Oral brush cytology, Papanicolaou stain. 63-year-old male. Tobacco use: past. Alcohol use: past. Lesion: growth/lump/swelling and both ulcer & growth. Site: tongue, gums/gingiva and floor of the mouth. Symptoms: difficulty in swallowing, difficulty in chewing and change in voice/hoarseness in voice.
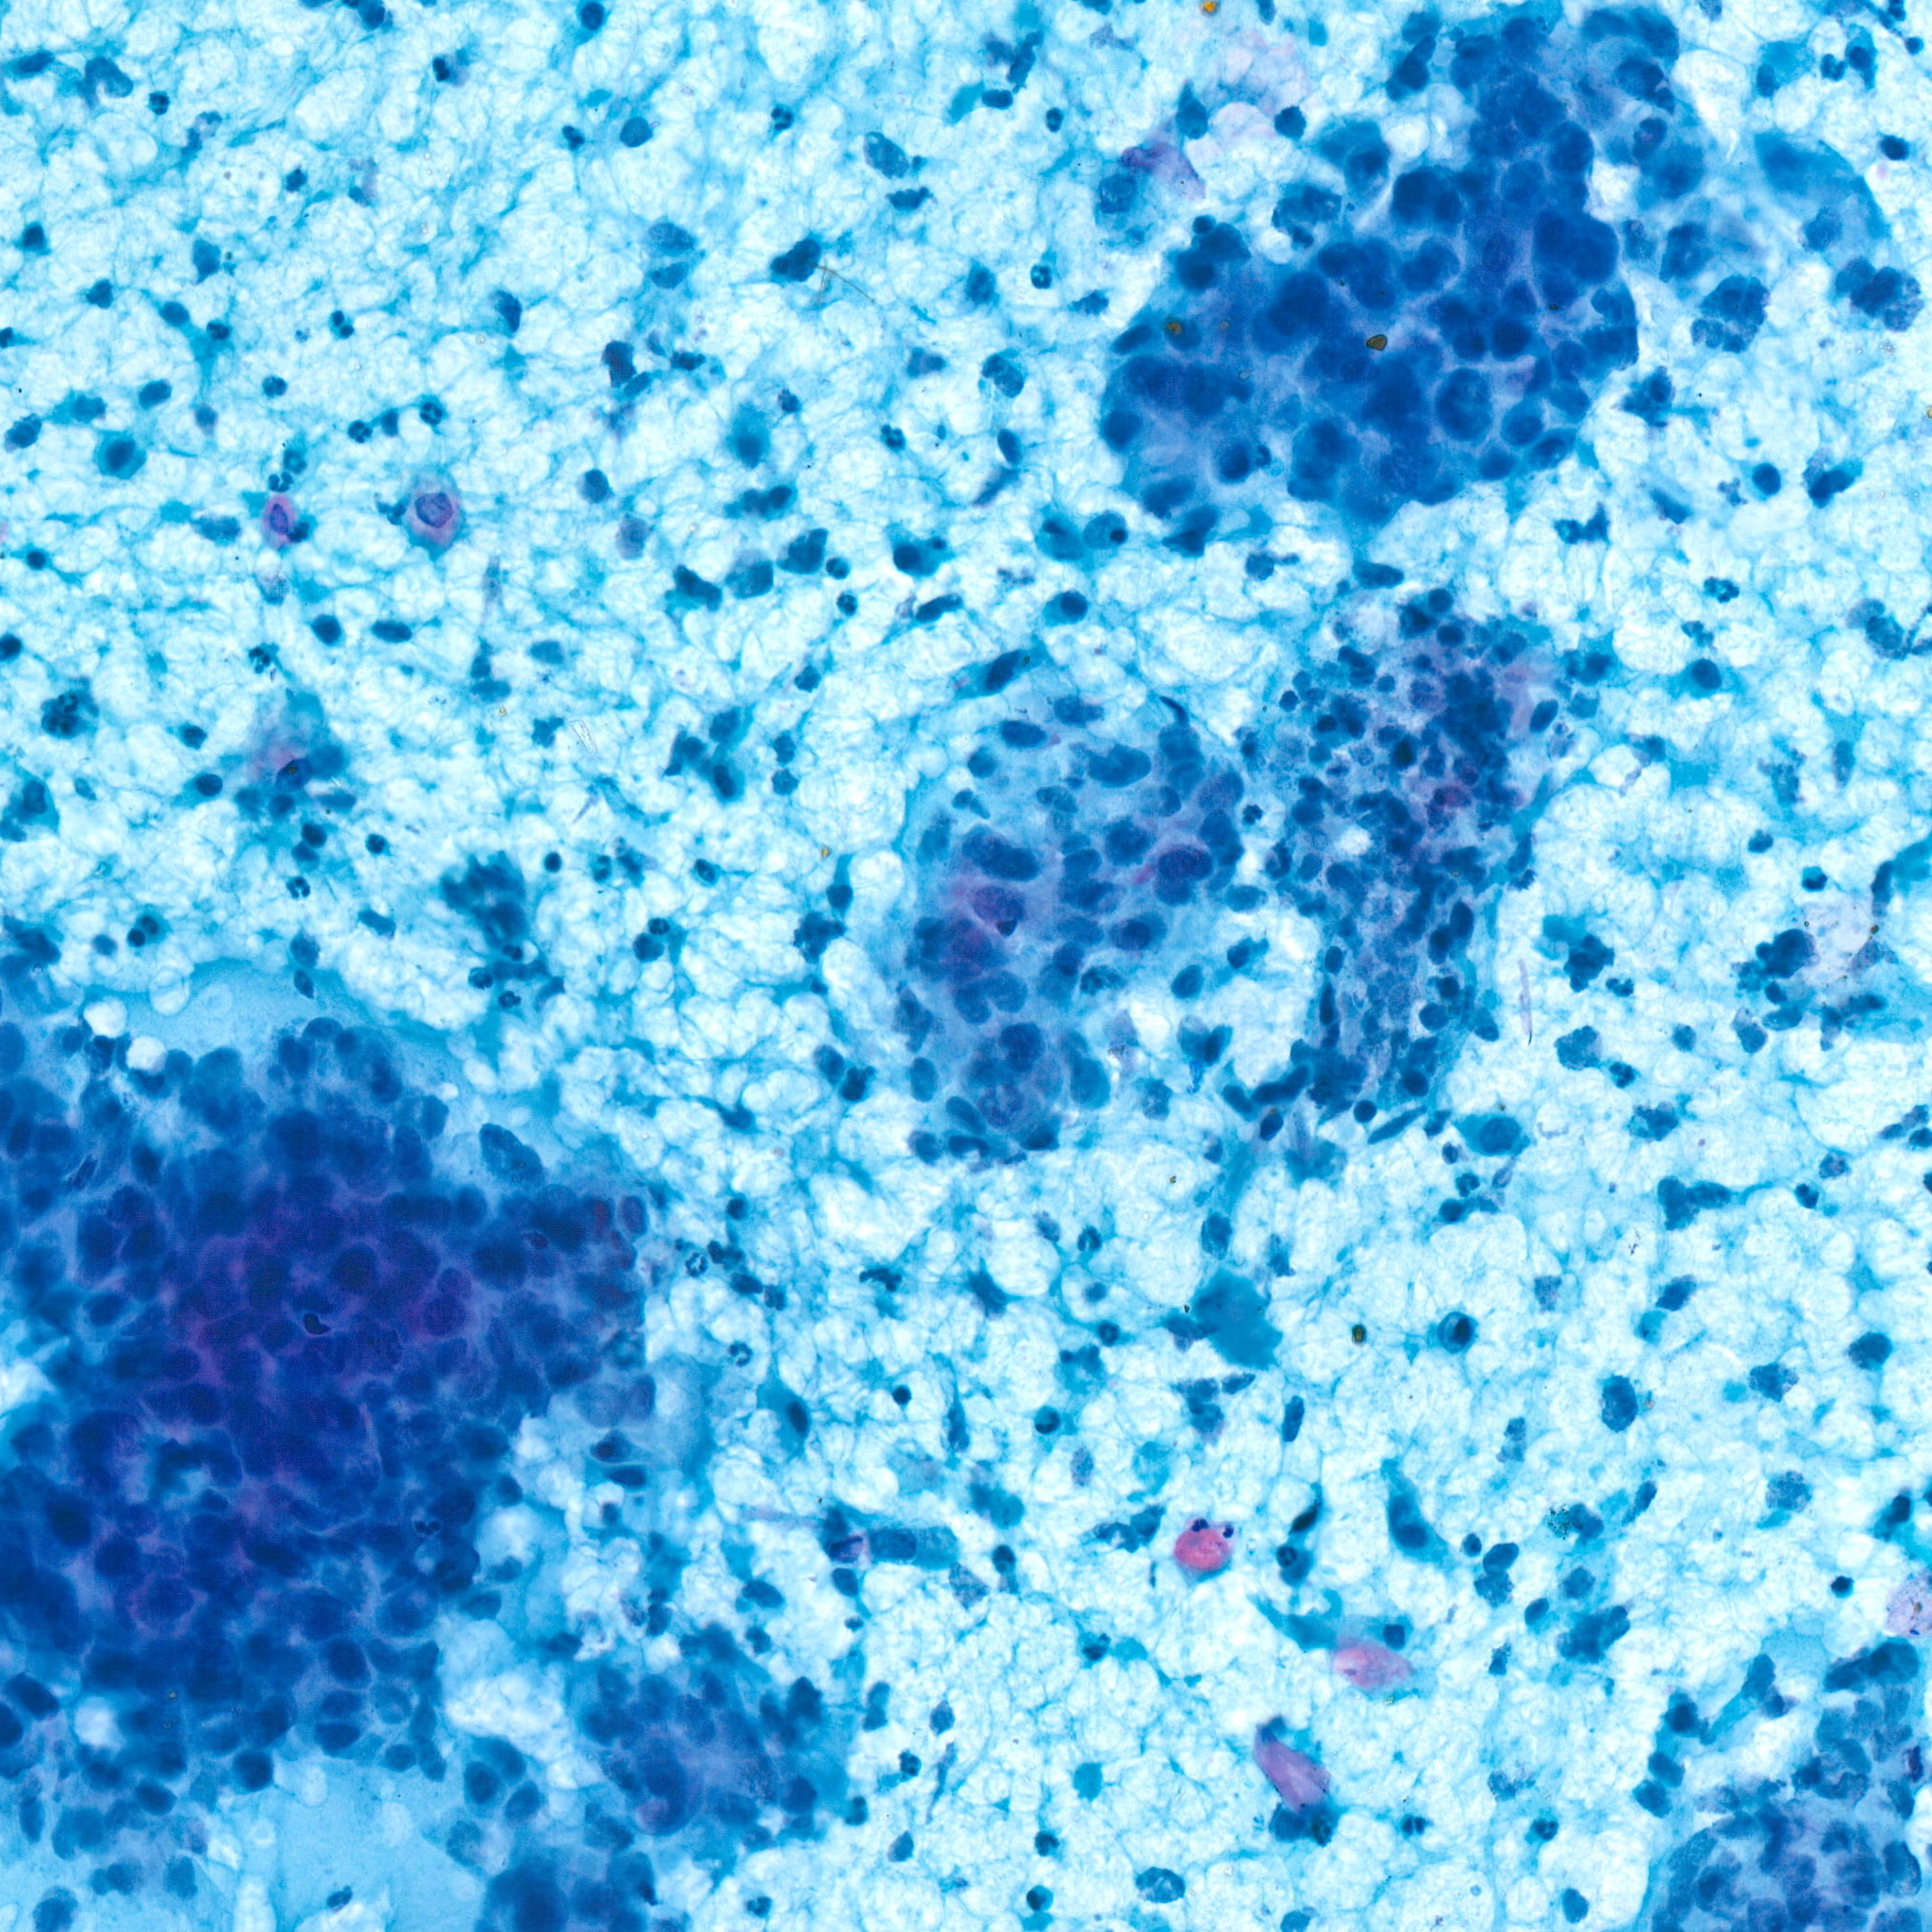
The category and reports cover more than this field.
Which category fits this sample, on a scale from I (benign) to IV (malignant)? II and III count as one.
Category IV: malignant cells.
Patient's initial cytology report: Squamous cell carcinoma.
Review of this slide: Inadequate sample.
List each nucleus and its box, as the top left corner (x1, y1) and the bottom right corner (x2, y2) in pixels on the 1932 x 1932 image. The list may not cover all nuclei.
Nuclei: x1=1513, y1=89, x2=1562, y2=135; x1=1554, y1=124, x2=1590, y2=175; x1=1502, y1=162, x2=1542, y2=203; x1=1393, y1=171, x2=1460, y2=233; x1=1194, y1=225, x2=1249, y2=259; x1=1540, y1=210, x2=1618, y2=286; x1=1404, y1=241, x2=1456, y2=292; x1=1175, y1=255, x2=1213, y2=292; x1=1347, y1=272, x2=1395, y2=308; x1=1283, y1=275, x2=1328, y2=321; x1=1255, y1=305, x2=1291, y2=351; x1=1492, y1=318, x2=1531, y2=363; x1=1129, y1=358, x2=1171, y2=401; x1=1184, y1=367, x2=1253, y2=415; x1=1440, y1=371, x2=1491, y2=444; x1=1502, y1=404, x2=1543, y2=445; x1=1107, y1=411, x2=1141, y2=449; x1=1292, y1=422, x2=1342, y2=478; x1=1428, y1=589, x2=1453, y2=610; x1=1435, y1=627, x2=1465, y2=644; x1=1340, y1=648, x2=1374, y2=687; x1=1055, y1=697, x2=1107, y2=726; x1=1532, y1=699, x2=1557, y2=734; x1=1317, y1=715, x2=1336, y2=732; x1=1345, y1=719, x2=1368, y2=740; x1=1002, y1=721, x2=1044, y2=745; x1=1160, y1=725, x2=1201, y2=758; x1=1392, y1=735, x2=1417, y2=769; x1=1089, y1=744, x2=1149, y2=787; x1=1167, y1=765, x2=1203, y2=798; x1=1199, y1=774, x2=1243, y2=808; x1=1435, y1=787, x2=1471, y2=808; x1=1291, y1=775, x2=1323, y2=825; x1=1202, y1=809, x2=1242, y2=864; x1=1105, y1=822, x2=1150, y2=867; x1=967, y1=833, x2=1037, y2=883; x1=1062, y1=846, x2=1102, y2=882; x1=1159, y1=846, x2=1211, y2=882; x1=1297, y1=853, x2=1322, y2=881; x1=1328, y1=864, x2=1364, y2=902; x1=1155, y1=875, x2=1193, y2=906; x1=972, y1=886, x2=1025, y2=927; x1=1447, y1=903, x2=1472, y2=954; x1=1061, y1=918, x2=1107, y2=946; x1=1110, y1=921, x2=1150, y2=949; x1=1428, y1=929, x2=1452, y2=965; x1=1057, y1=944, x2=1083, y2=975; x1=1325, y1=947, x2=1343, y2=974; x1=1173, y1=966, x2=1202, y2=999; x1=987, y1=973, x2=1029, y2=1011; x1=956, y1=983, x2=989, y2=1024; x1=1322, y1=983, x2=1336, y2=1026; x1=1419, y1=1003, x2=1447, y2=1029; x1=306, y1=1017, x2=341, y2=1040; x1=1003, y1=1021, x2=1042, y2=1069; x1=280, y1=1038, x2=311, y2=1078; x1=372, y1=1056, x2=403, y2=1104; x1=911, y1=1058, x2=936, y2=1103; x1=1253, y1=1065, x2=1308, y2=1104; x1=1404, y1=1072, x2=1428, y2=1097; x1=1353, y1=1102, x2=1378, y2=1123; x1=946, y1=1096, x2=986, y2=1134; x1=1260, y1=1111, x2=1281, y2=1139; x1=276, y1=1109, x2=320, y2=1158; x1=394, y1=1126, x2=421, y2=1164; x1=39, y1=1127, x2=82, y2=1173; x1=341, y1=1119, x2=394, y2=1195; x1=132, y1=1144, x2=160, y2=1189; x1=457, y1=1186, x2=485, y2=1224; x1=382, y1=1194, x2=449, y2=1227; x1=619, y1=1196, x2=647, y2=1233; x1=201, y1=1198, x2=243, y2=1234; x1=294, y1=1207, x2=342, y2=1257; x1=534, y1=1210, x2=586, y2=1255; x1=84, y1=1214, x2=121, y2=1257; x1=471, y1=1240, x2=526, y2=1291; x1=334, y1=1247, x2=375, y2=1290; x1=246, y1=1244, x2=289, y2=1318; x1=440, y1=1270, x2=469, y2=1297; x1=191, y1=1273, x2=238, y2=1316; x1=88, y1=1292, x2=126, y2=1324; x1=426, y1=1297, x2=462, y2=1333; x1=264, y1=1323, x2=293, y2=1354; x1=164, y1=1349, x2=200, y2=1378; x1=148, y1=1384, x2=220, y2=1424; x1=461, y1=1429, x2=507, y2=1461; x1=73, y1=1412, x2=143, y2=1485; x1=196, y1=1433, x2=243, y2=1485; x1=5, y1=1466, x2=45, y2=1513; x1=290, y1=1501, x2=333, y2=1529; x1=51, y1=1489, x2=95, y2=1552; x1=187, y1=1513, x2=230, y2=1553; x1=342, y1=1520, x2=406, y2=1554; x1=93, y1=1535, x2=138, y2=1574; x1=246, y1=1540, x2=312, y2=1577; x1=13, y1=1566, x2=79, y2=1631; x1=141, y1=1578, x2=194, y2=1626; x1=390, y1=1588, x2=435, y2=1625; x1=290, y1=1589, x2=355, y2=1637; x1=403, y1=1642, x2=438, y2=1677; x1=200, y1=1639, x2=238, y2=1684; x1=243, y1=1634, x2=303, y2=1690; x1=324, y1=1641, x2=371, y2=1690; x1=8, y1=1675, x2=59, y2=1720; x1=0, y1=1704, x2=24, y2=1749; x1=231, y1=1752, x2=272, y2=1791